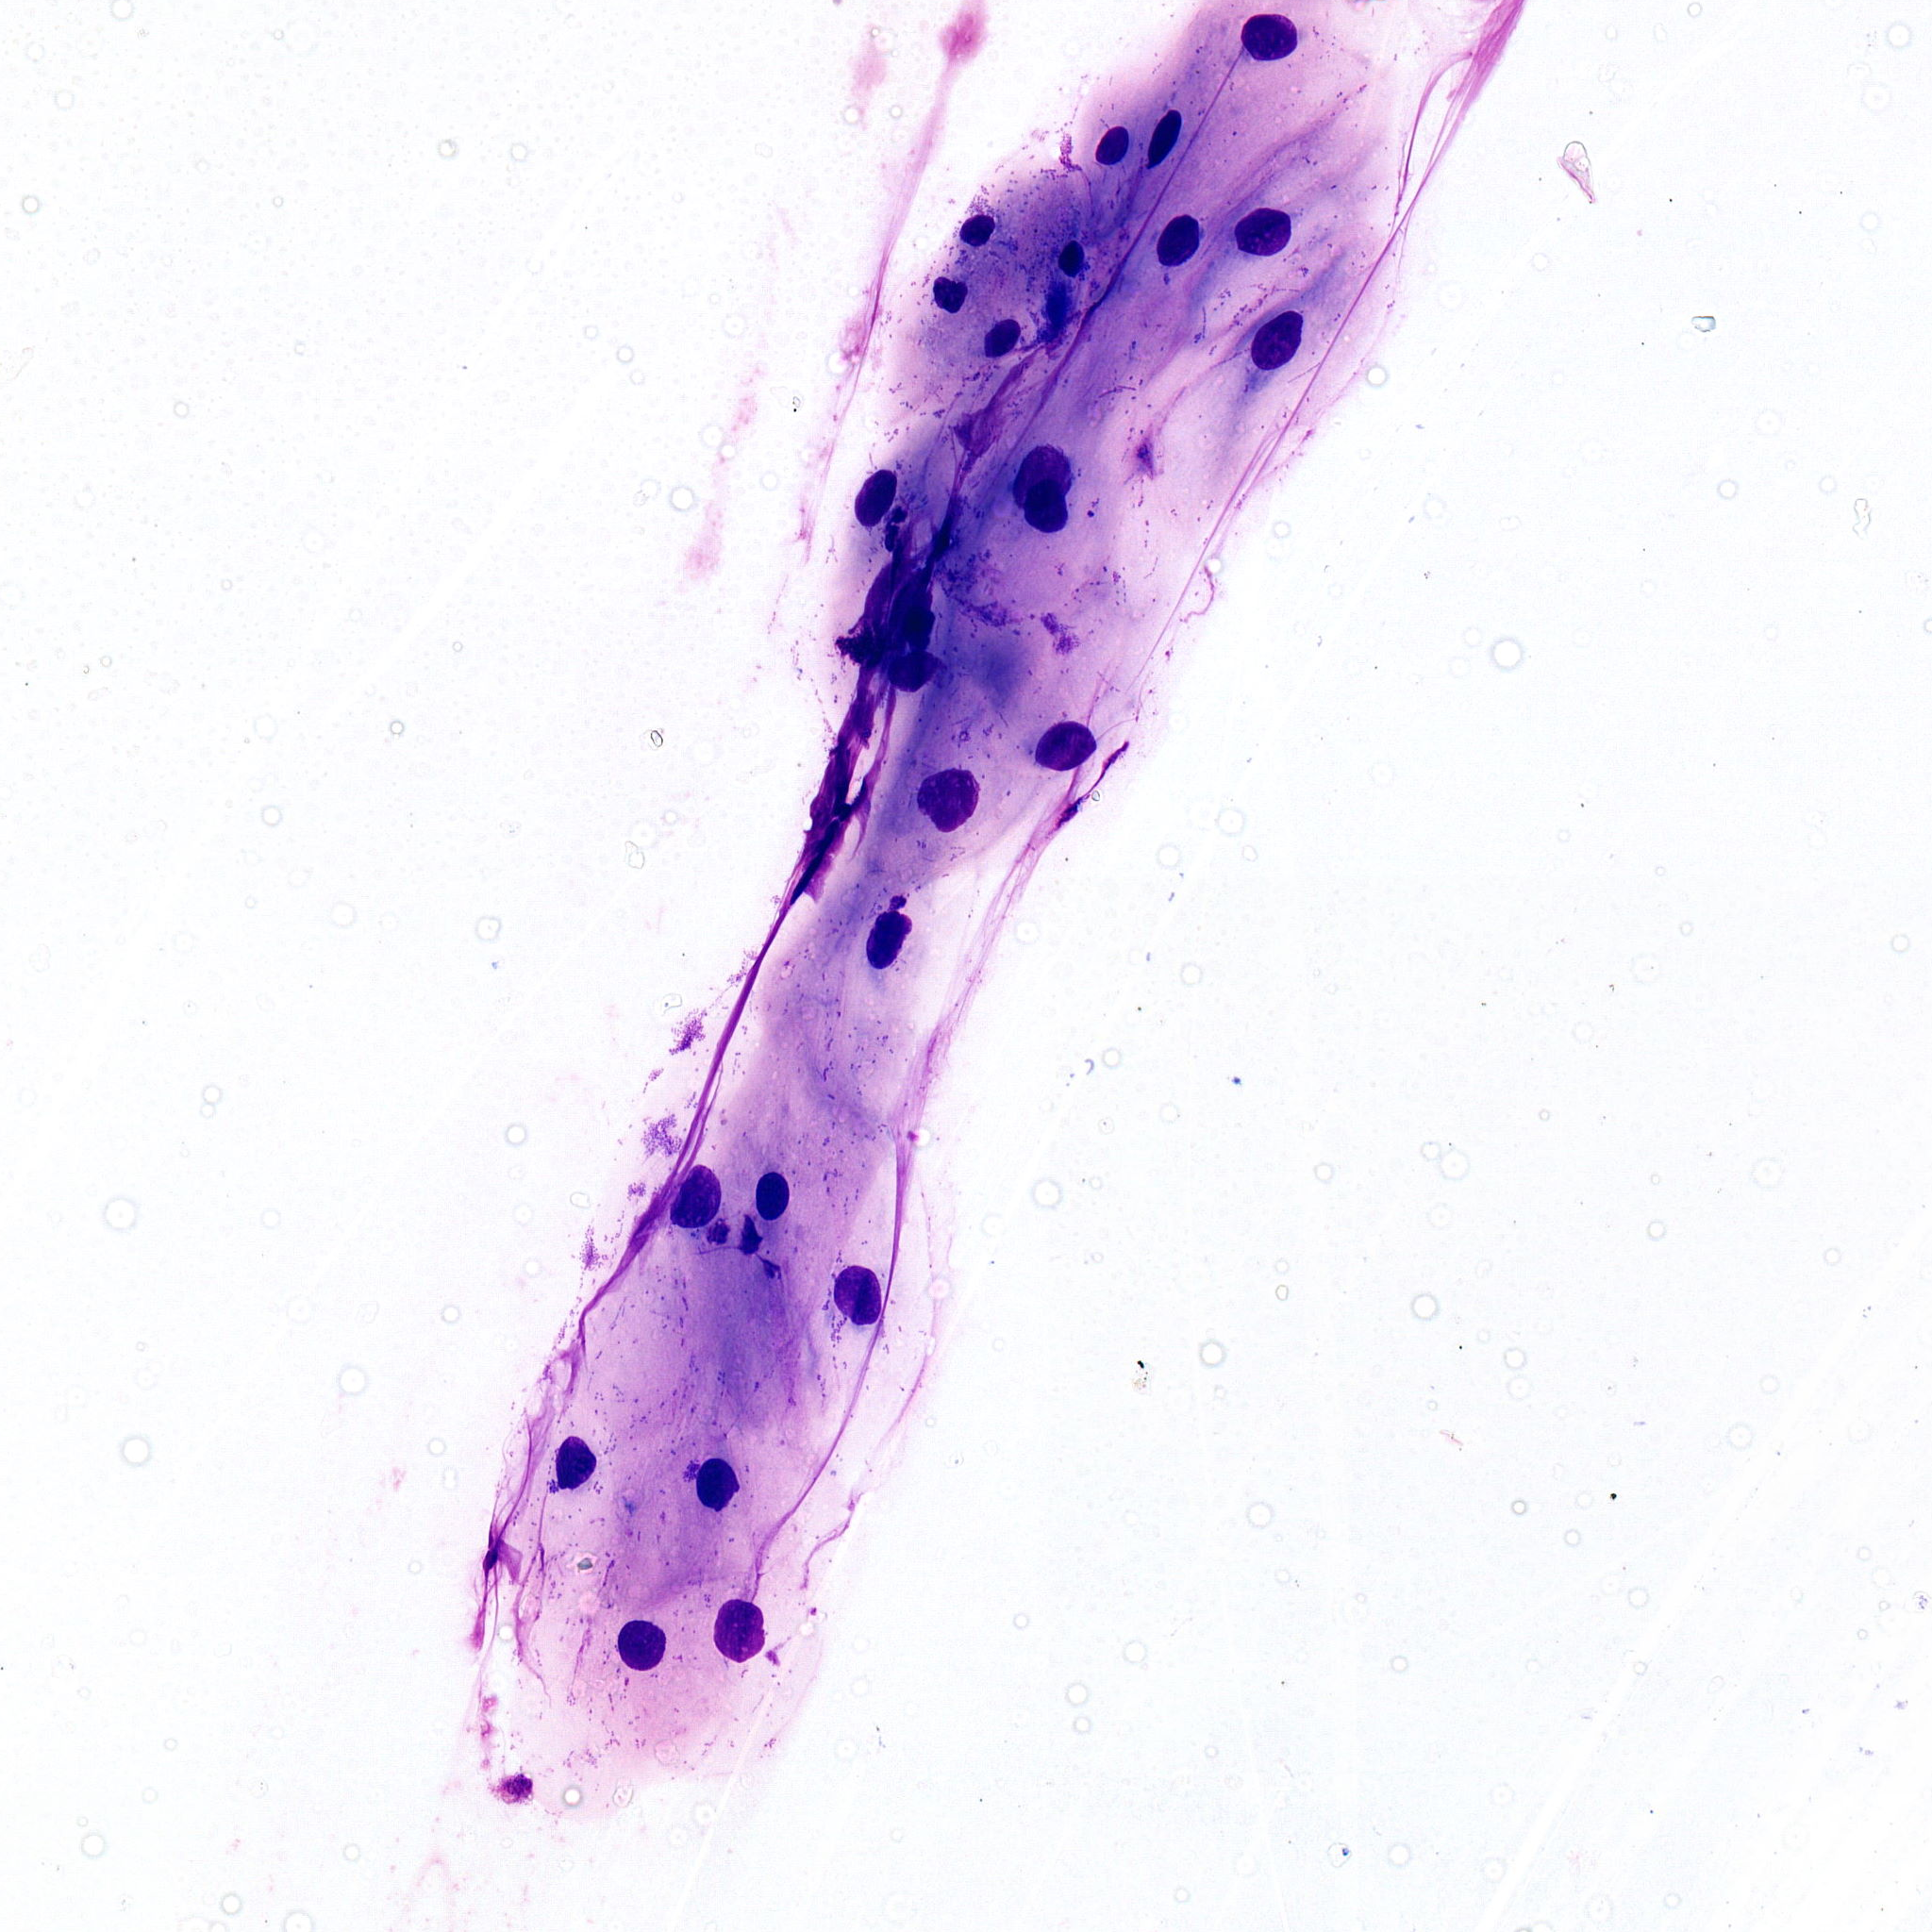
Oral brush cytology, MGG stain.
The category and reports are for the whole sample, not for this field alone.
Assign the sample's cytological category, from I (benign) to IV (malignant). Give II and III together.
Category II or III: mild changes up to atypical or suspicious cells, not definitely malignant.
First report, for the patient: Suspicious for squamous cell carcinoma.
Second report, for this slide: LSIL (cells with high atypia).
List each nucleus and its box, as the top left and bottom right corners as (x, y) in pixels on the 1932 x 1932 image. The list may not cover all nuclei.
Nuclei: (1241, 14), (1297, 60); (1150, 113), (1178, 162); (1097, 128), (1129, 165); (963, 217), (992, 244); (1234, 208), (1291, 256); (1156, 215), (1203, 266); (1059, 242), (1081, 275); (935, 277), (958, 312); (986, 321), (1019, 357); (1252, 310), (1303, 369); (1015, 448), (1073, 504); (854, 470), (896, 526); (1022, 478), (1067, 532); (890, 653), (936, 690); (1035, 721), (1095, 771); (916, 768), (979, 831); (866, 909), (911, 968); (756, 1172), (789, 1220); (670, 1167), (720, 1228); (833, 1265), (880, 1324); (555, 1436), (595, 1488); (695, 1457), (739, 1510); (714, 1599), (764, 1662); (617, 1620), (665, 1670)